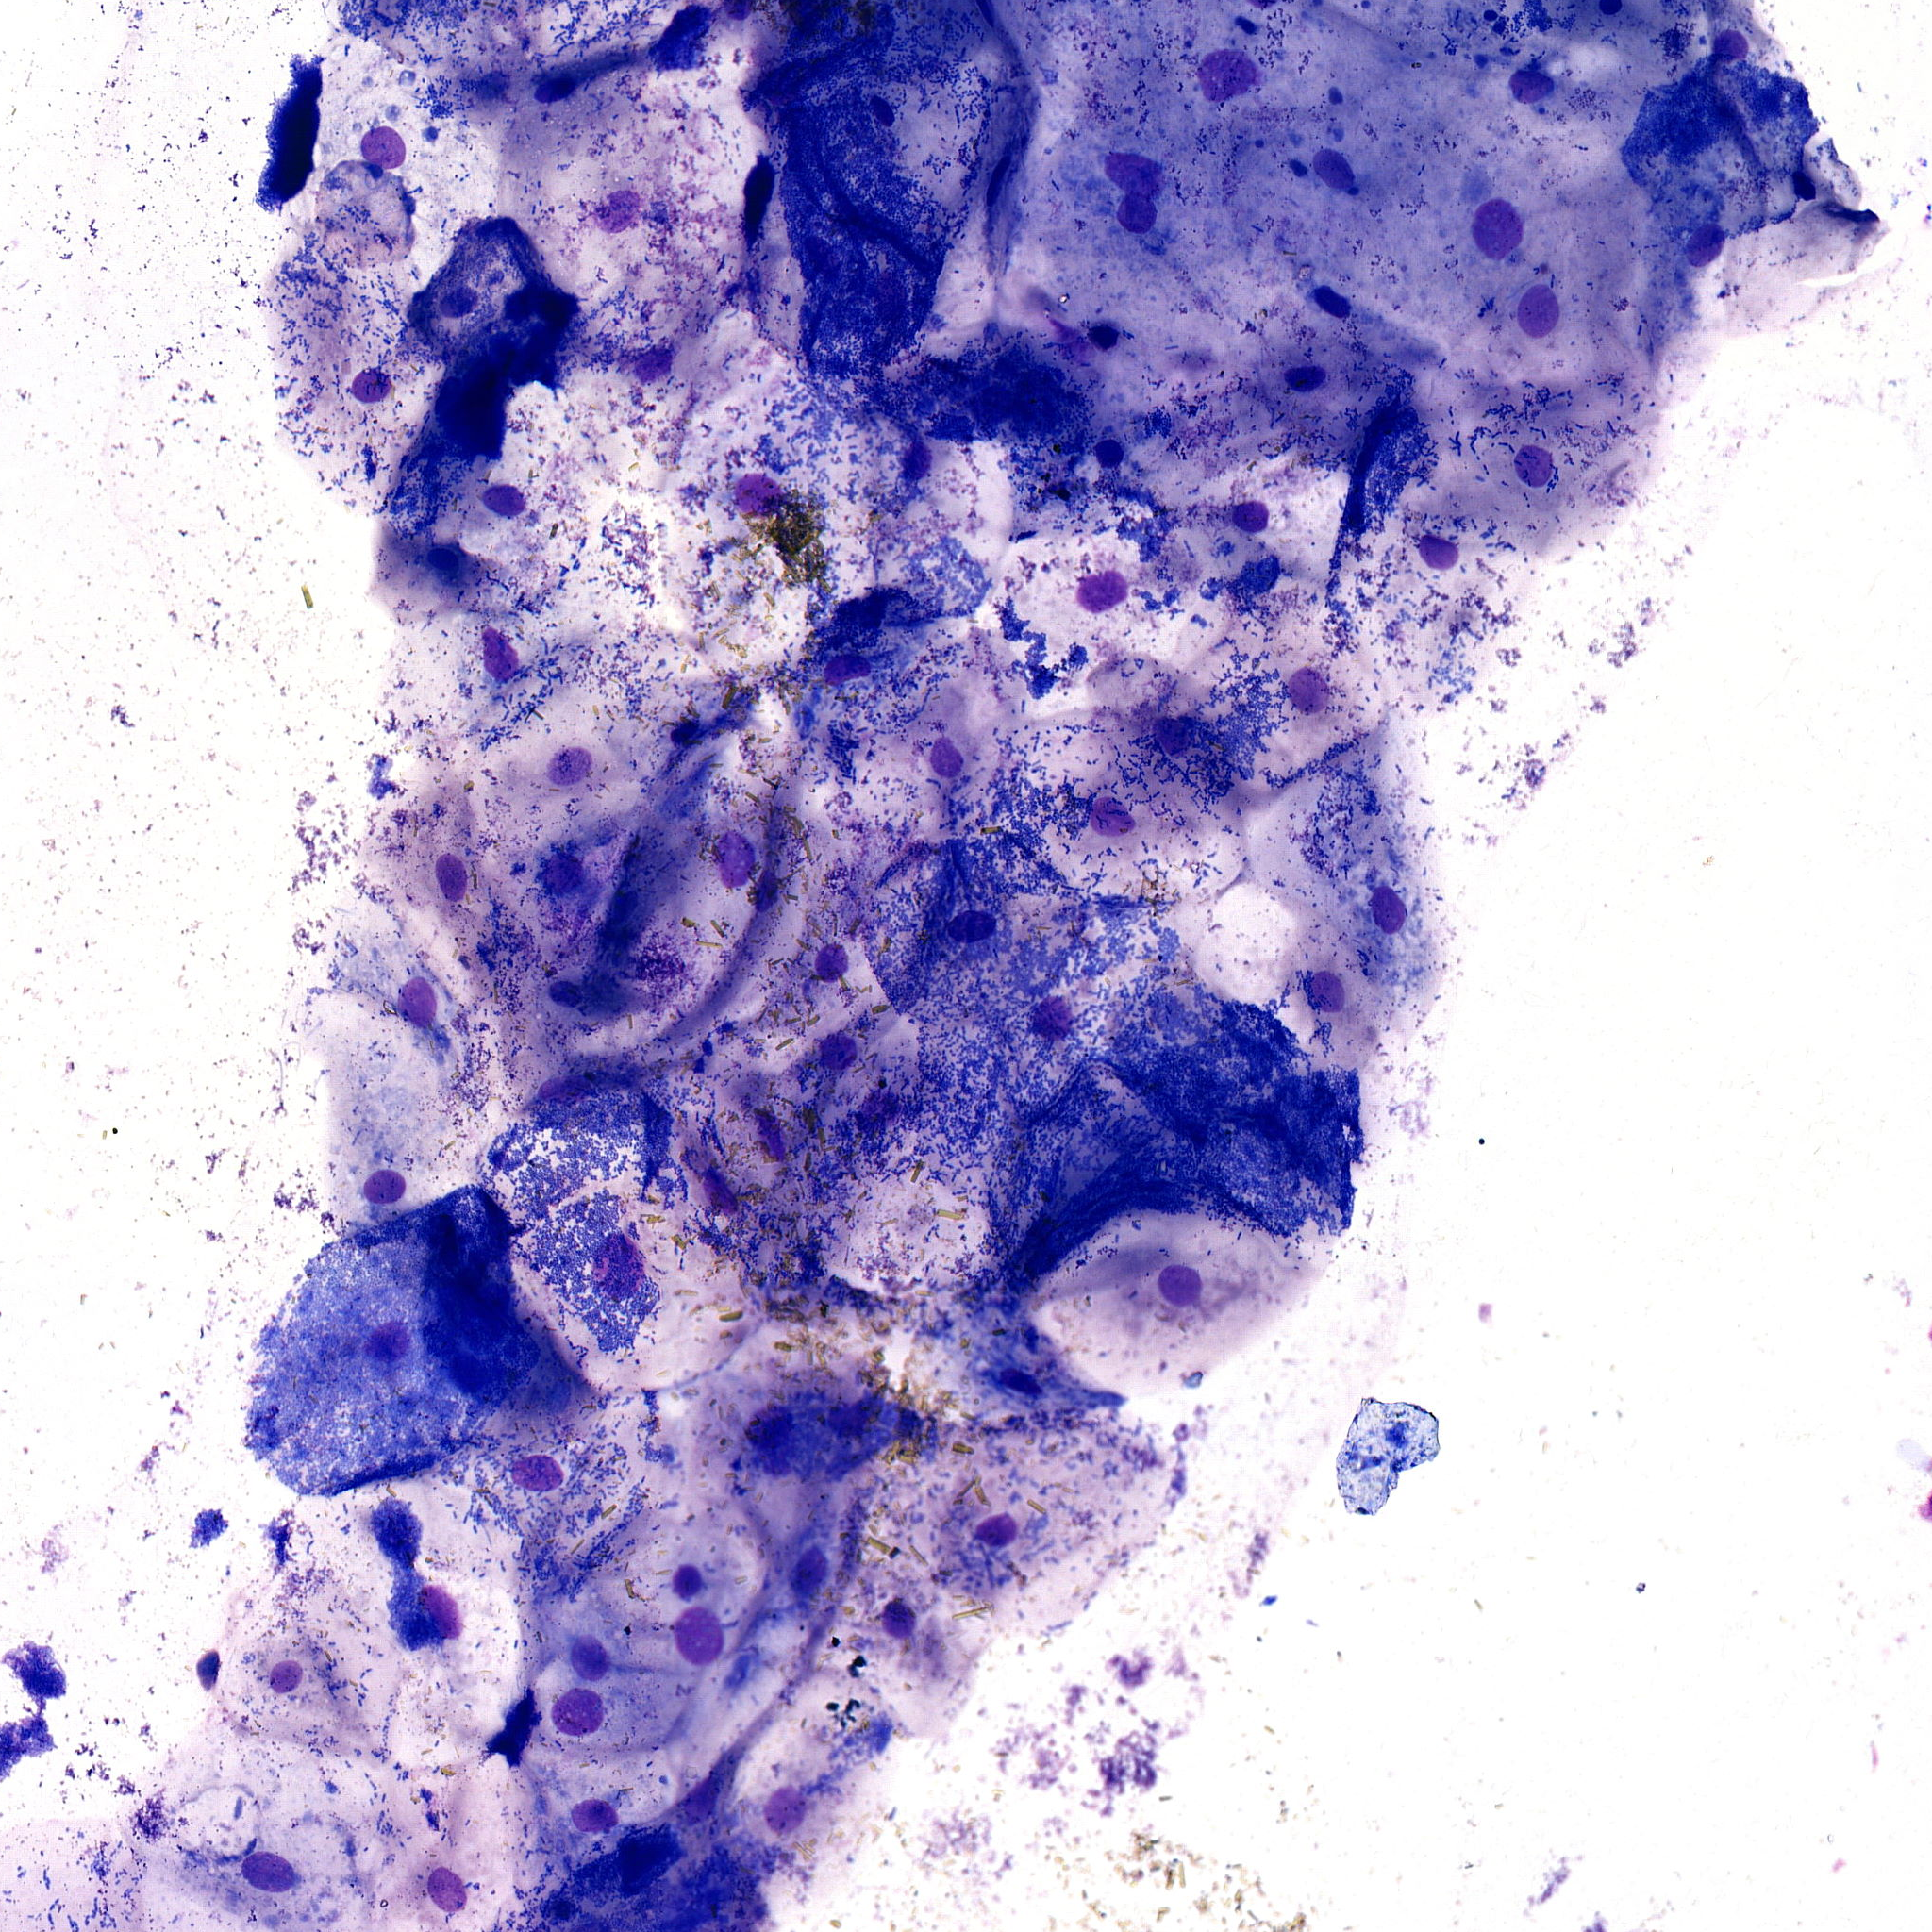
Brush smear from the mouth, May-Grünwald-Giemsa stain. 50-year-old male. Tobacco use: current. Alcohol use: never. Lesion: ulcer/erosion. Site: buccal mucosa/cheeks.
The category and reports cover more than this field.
Sample category I (scale I to IV): normal or benign squamous epithelial cells, no cytological atypia.
First report, for the patient: Normal.
Second report, for this slide: NILM.
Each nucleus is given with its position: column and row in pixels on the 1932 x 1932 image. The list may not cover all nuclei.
Nuclei: column 740, row 10; column 1731, row 47; column 1230, row 75; column 1532, row 86; column 383, row 148; column 1333, row 168; column 1133, row 175; column 619, row 211; column 1136, row 215; column 1499, row 229; column 1705, row 245; column 1538, row 311; column 656, row 363; column 1305, row 378; column 371, row 385; column 918, row 460; column 1534, row 467; column 505, row 500; column 1249, row 518; column 1441, row 557; column 1102, row 592; column 500, row 654; column 1310, row 691; column 1173, row 737; column 946, row 757; column 570, row 766; column 1112, row 817; column 736, row 860; column 563, row 873; column 451, row 877; column 1390, row 909; column 832, row 962; column 1328, row 992; column 565, row 994; column 417, row 1003; column 1053, row 1018; column 837, row 1051; column 883, row 1110; column 383, row 1187; column 618, row 1268; column 1181, row 1286; column 390, row 1342; column 538, row 1474; column 996, row 1530; column 811, row 1572; column 685, row 1583; column 898, row 1619; column 699, row 1634; column 590, row 1657; column 286, row 1677; column 577, row 1712; column 786, row 1810; column 595, row 1814; column 269, row 1873; column 447, row 1889